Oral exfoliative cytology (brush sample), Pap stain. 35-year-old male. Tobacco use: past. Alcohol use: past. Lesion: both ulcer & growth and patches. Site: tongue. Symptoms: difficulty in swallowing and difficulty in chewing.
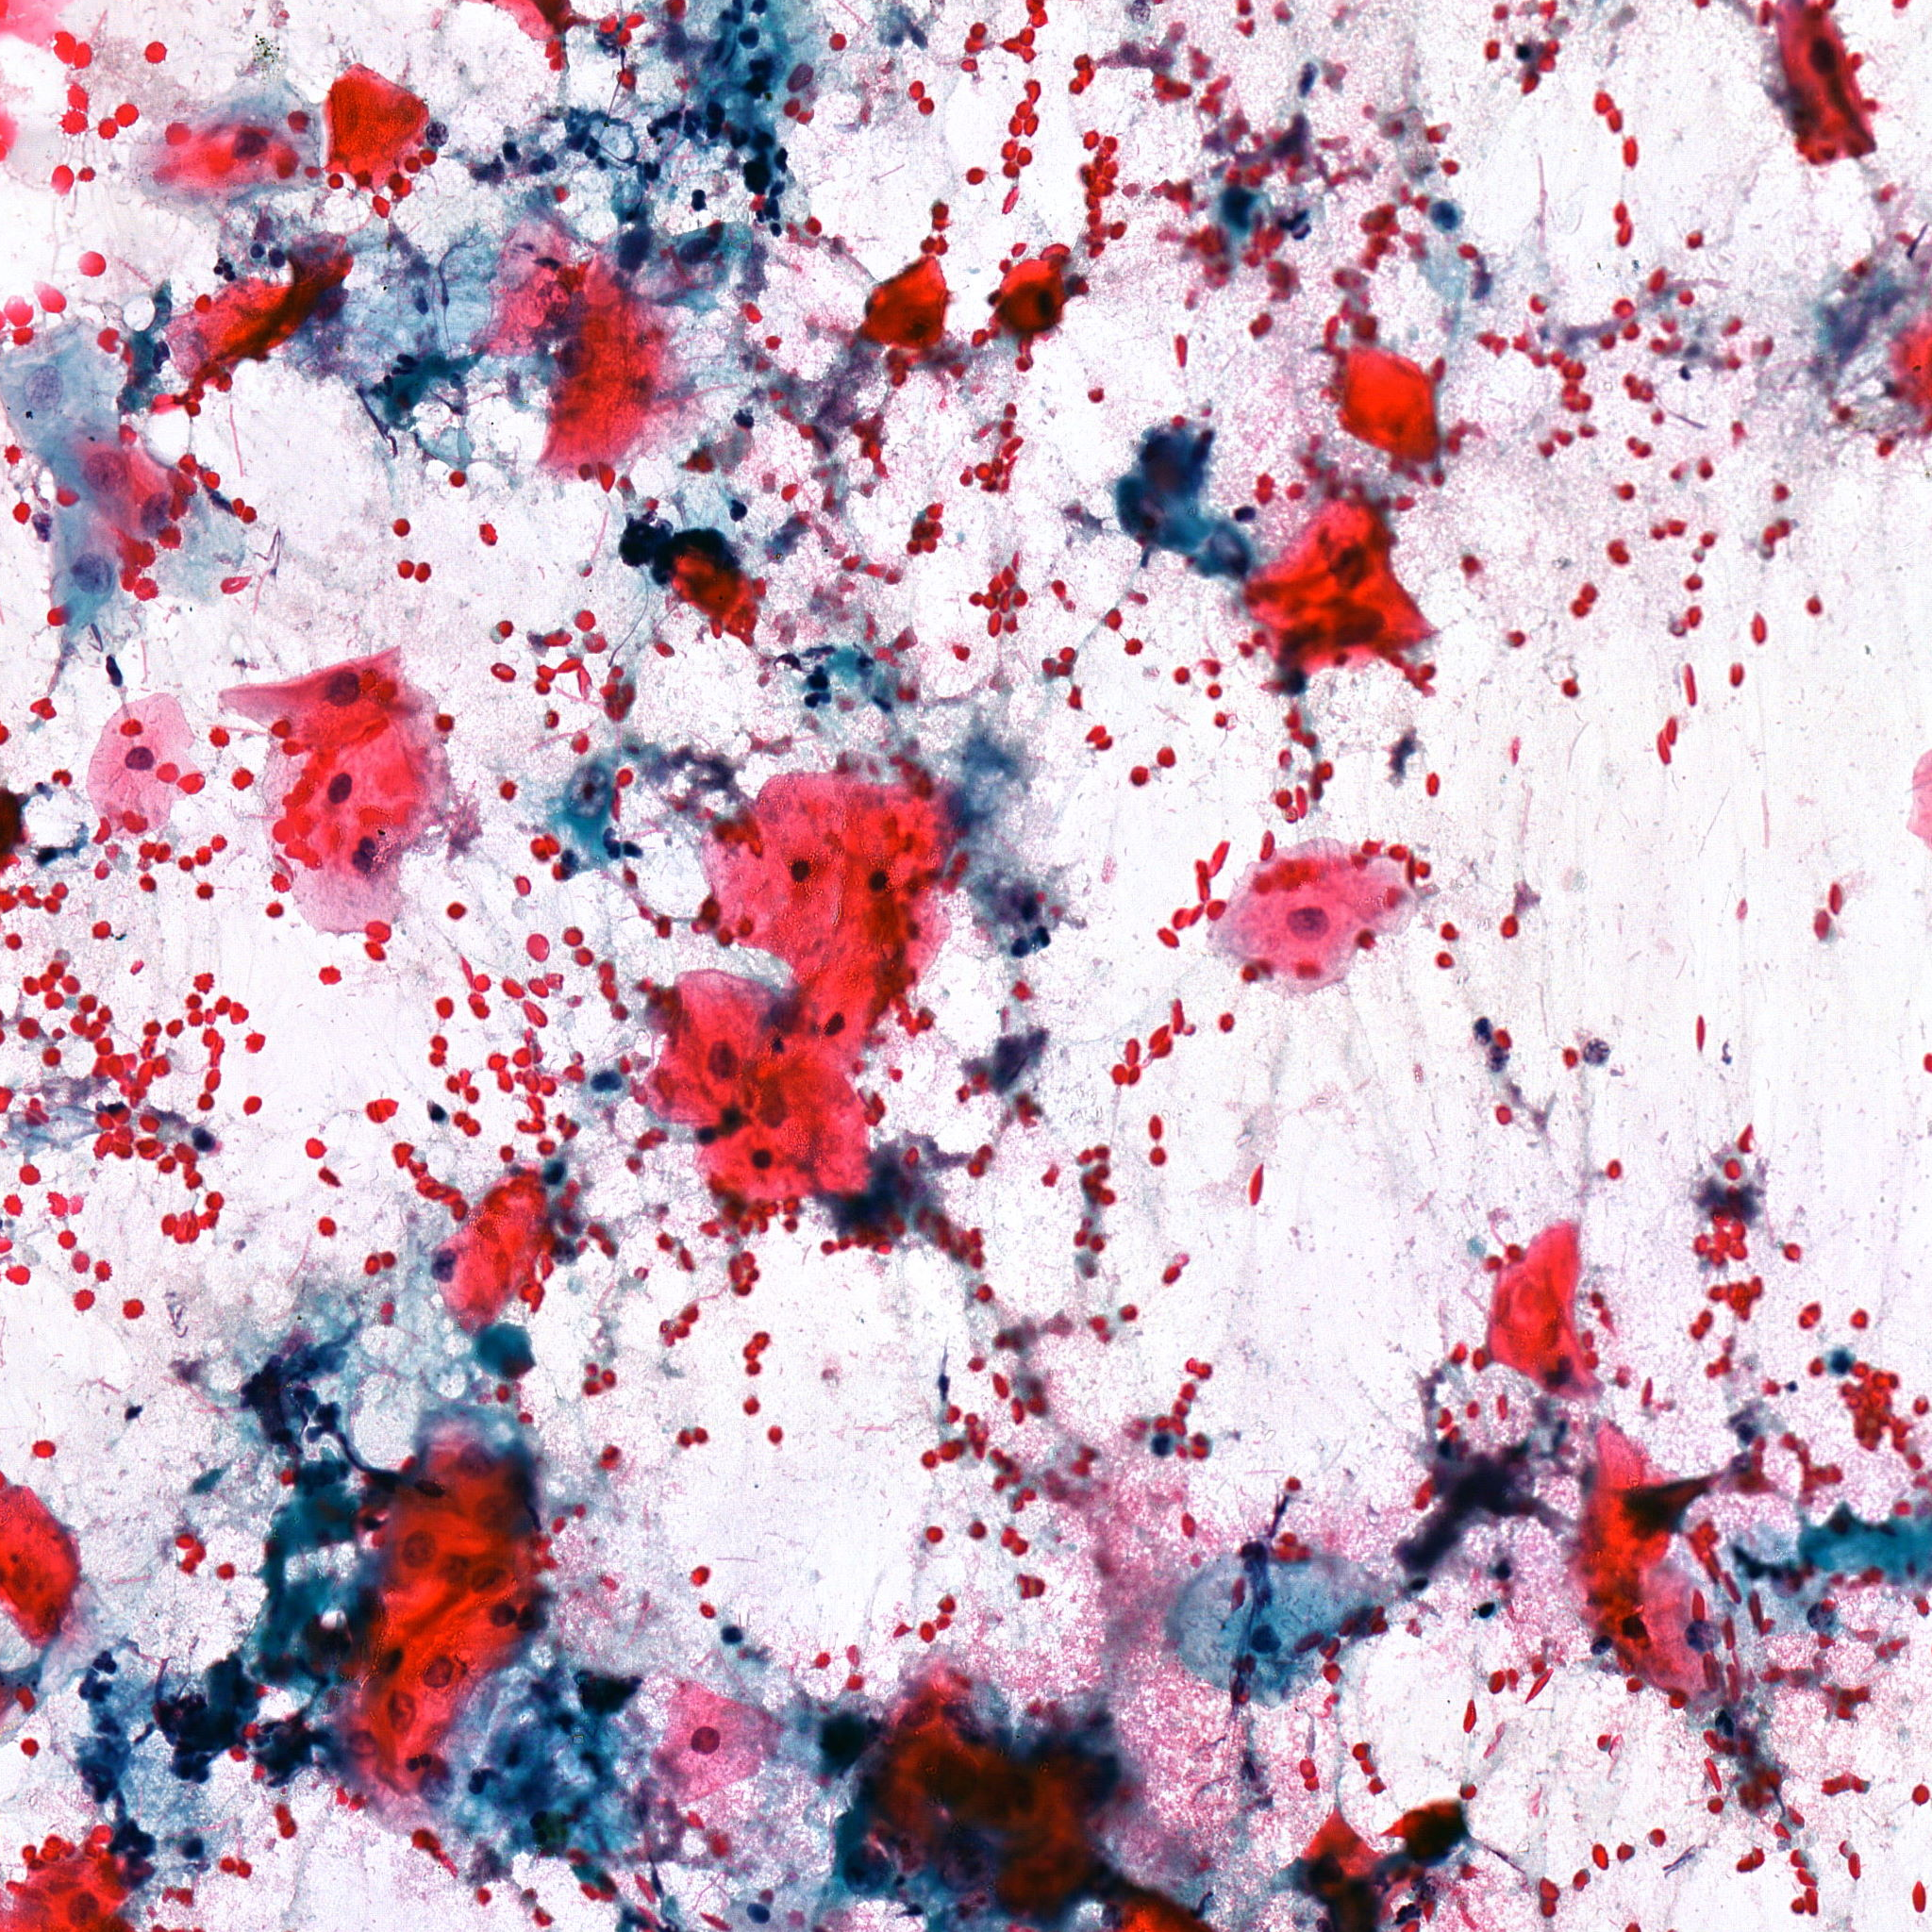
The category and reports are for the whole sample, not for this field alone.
The sample was graded category IV on a scale from I to IV: malignant cells.
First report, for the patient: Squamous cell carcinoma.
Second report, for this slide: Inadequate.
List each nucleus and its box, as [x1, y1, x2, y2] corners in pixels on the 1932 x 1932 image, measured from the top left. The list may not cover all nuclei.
Nuclei: [1812, 42, 1839, 72]; [788, 65, 813, 92]; [233, 135, 268, 158]; [678, 238, 714, 264]; [536, 283, 568, 319]; [1039, 291, 1053, 315]; [908, 324, 925, 338]; [559, 340, 591, 376]; [24, 366, 62, 410]; [86, 454, 125, 491]; [75, 556, 109, 591]; [1336, 606, 1383, 643]; [325, 672, 358, 707]; [125, 747, 154, 769]; [327, 773, 352, 806]; [791, 860, 808, 881]; [869, 871, 887, 889]; [1289, 908, 1329, 942]; [824, 1012, 844, 1036]; [708, 1040, 738, 1078]; [431, 1250, 455, 1281]; [474, 1493, 516, 1533]; [401, 1530, 436, 1569]; [13, 1565, 28, 1591]; [473, 1568, 507, 1594]; [424, 1659, 450, 1688]; [391, 1690, 414, 1732]; [691, 1726, 720, 1754]; [68, 1892, 98, 1925]